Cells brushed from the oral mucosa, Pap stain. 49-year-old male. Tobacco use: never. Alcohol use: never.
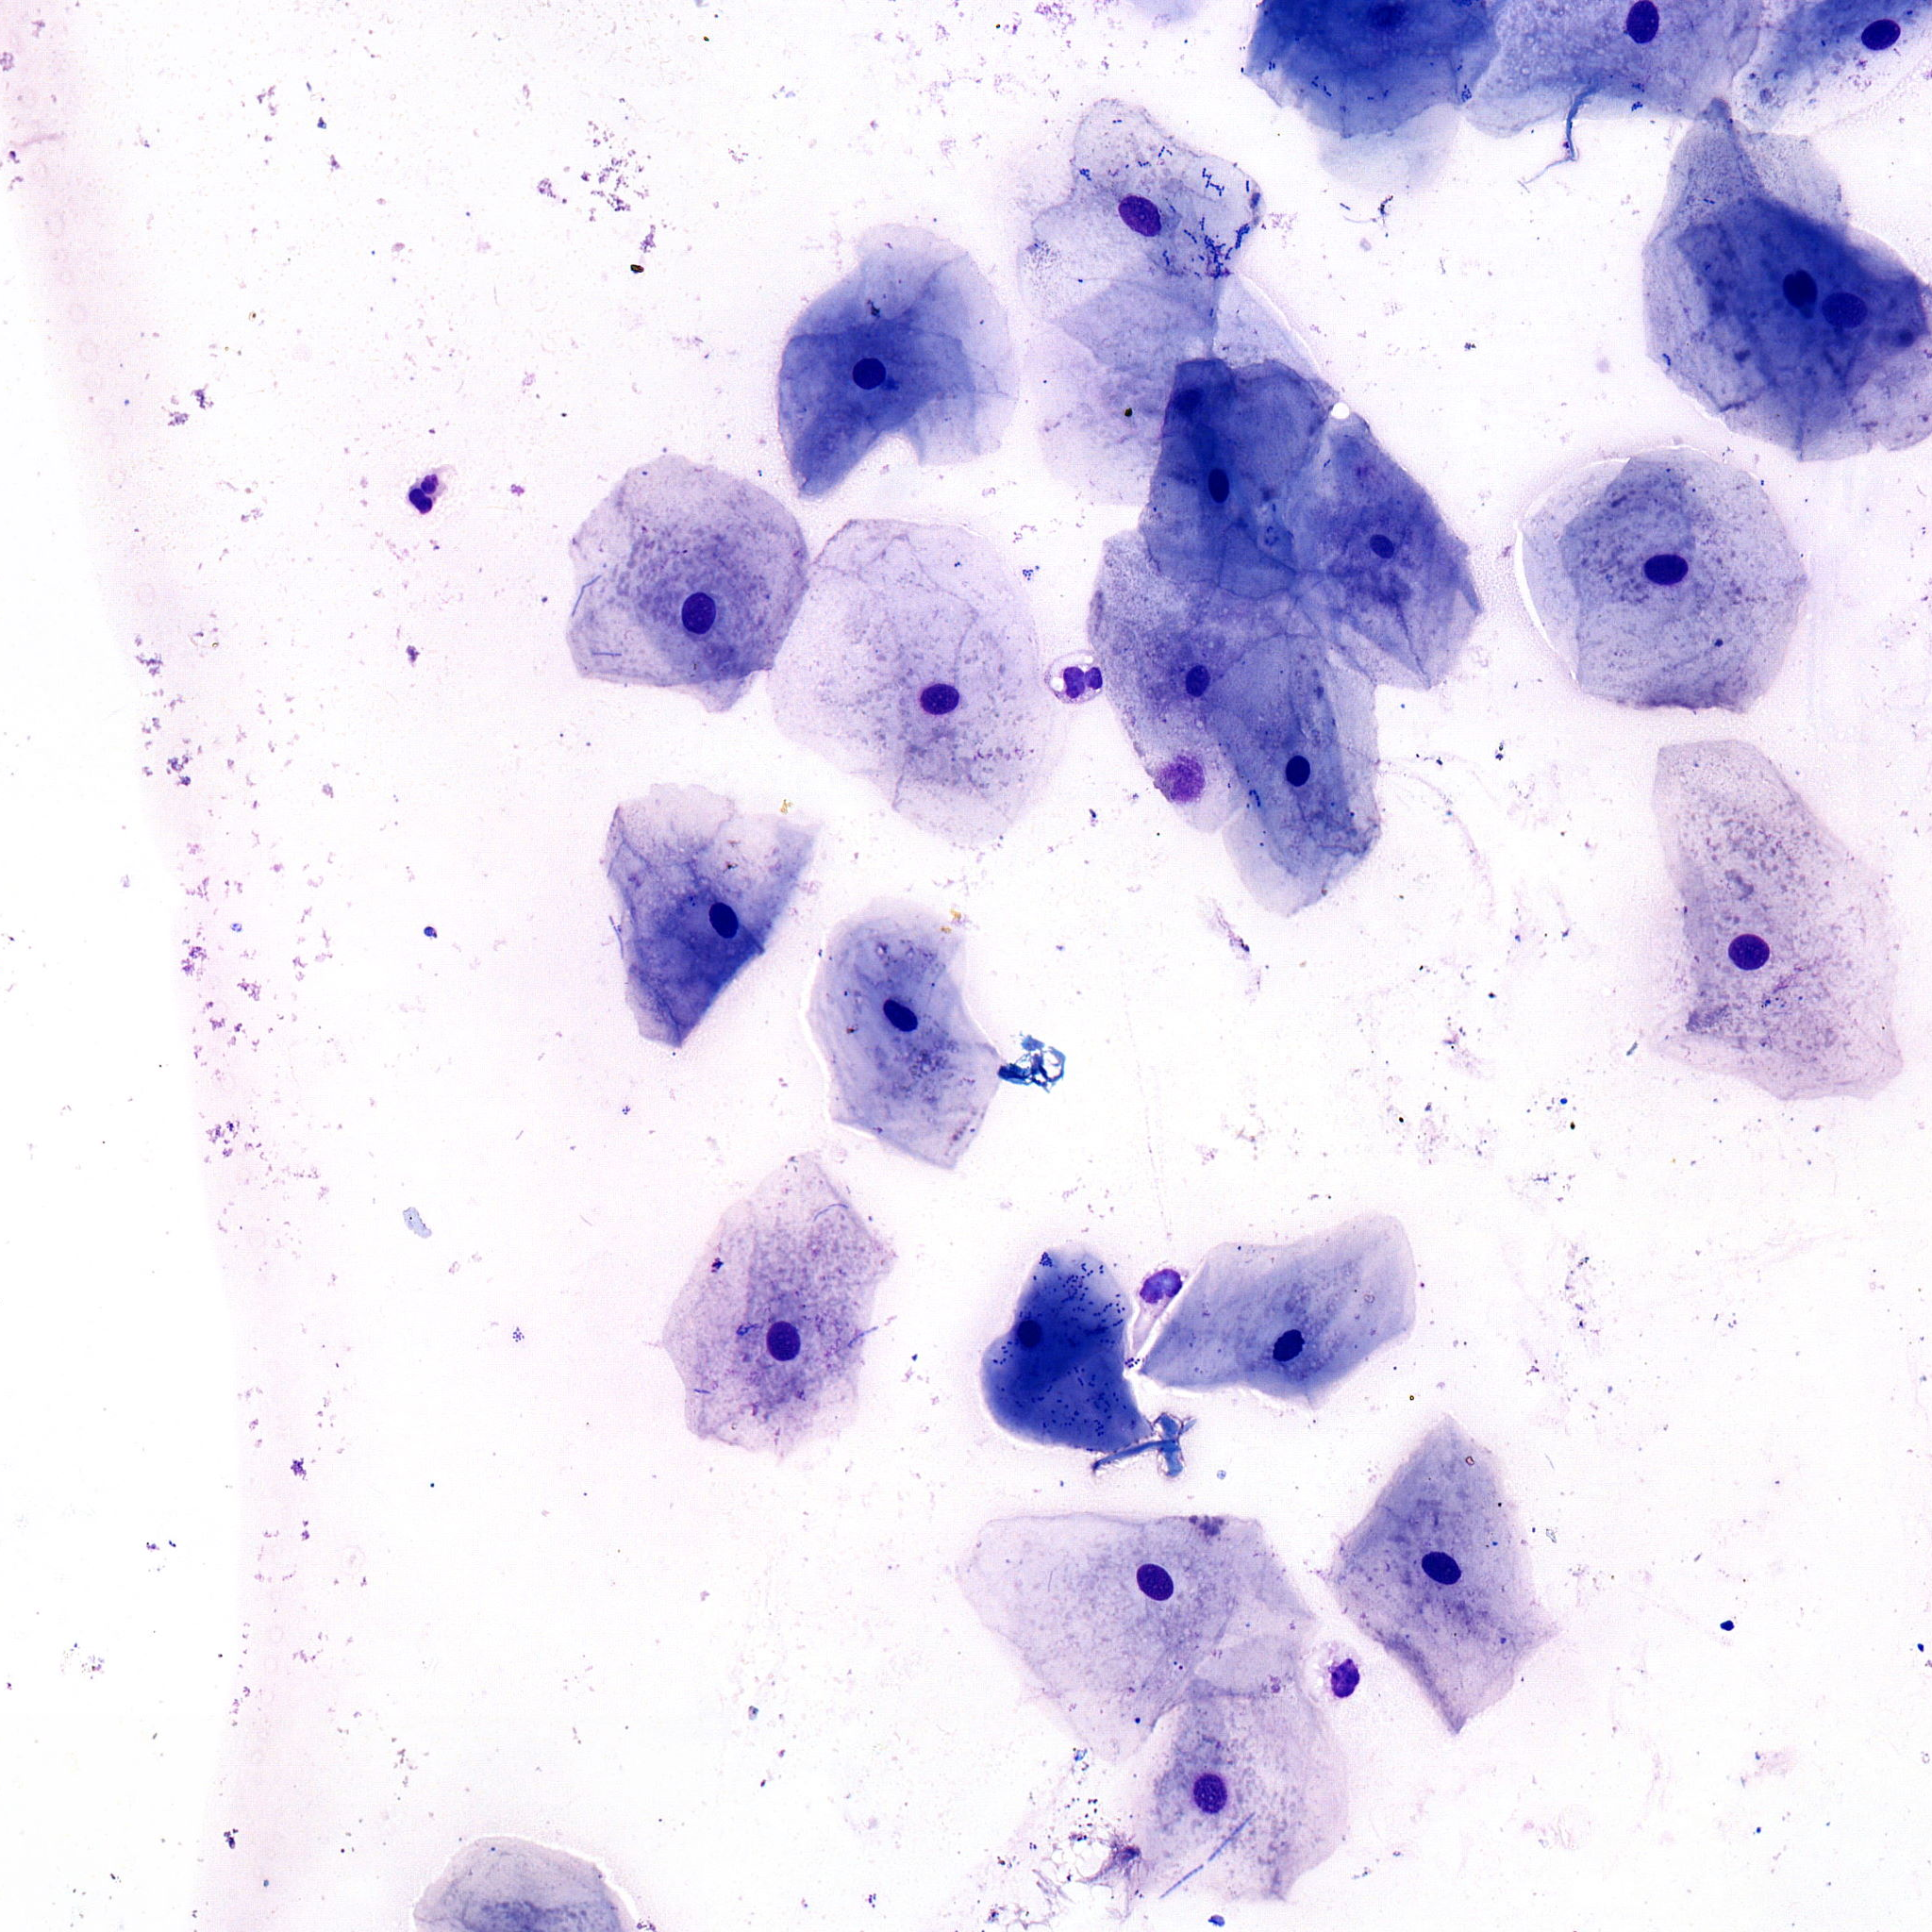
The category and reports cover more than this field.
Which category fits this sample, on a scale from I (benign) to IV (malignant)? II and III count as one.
Category I: normal or benign squamous epithelial cells, no cytological atypia.
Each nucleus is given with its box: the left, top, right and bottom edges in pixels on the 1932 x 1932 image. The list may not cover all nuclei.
Nuclei: left=1371, top=3, right=1405, bottom=31; left=1626, top=0, right=1660, bottom=44; left=1859, top=18, right=1902, bottom=50; left=1119, top=195, right=1161, bottom=236; left=1784, top=271, right=1817, bottom=308; left=1823, top=294, right=1866, bottom=326; left=853, top=357, right=886, bottom=390; left=1175, top=388, right=1203, bottom=413; left=1207, top=468, right=1230, bottom=504; left=1370, top=535, right=1393, bottom=558; left=1644, top=553, right=1689, bottom=585; left=681, top=592, right=716, bottom=634; left=1185, top=664, right=1210, bottom=697; left=920, top=684, right=960, bottom=715; left=1285, top=755, right=1310, bottom=788; left=708, top=903, right=738, bottom=939; left=1728, top=934, right=1770, bottom=970; left=882, top=999, right=917, bottom=1031; left=766, top=1322, right=800, bottom=1361; left=1273, top=1329, right=1306, bottom=1361; left=1421, top=1552, right=1461, bottom=1585; left=1135, top=1563, right=1174, bottom=1601; left=1192, top=1773, right=1226, bottom=1813
Original report on the patient: Normal.
Later read of this slide: NILM.